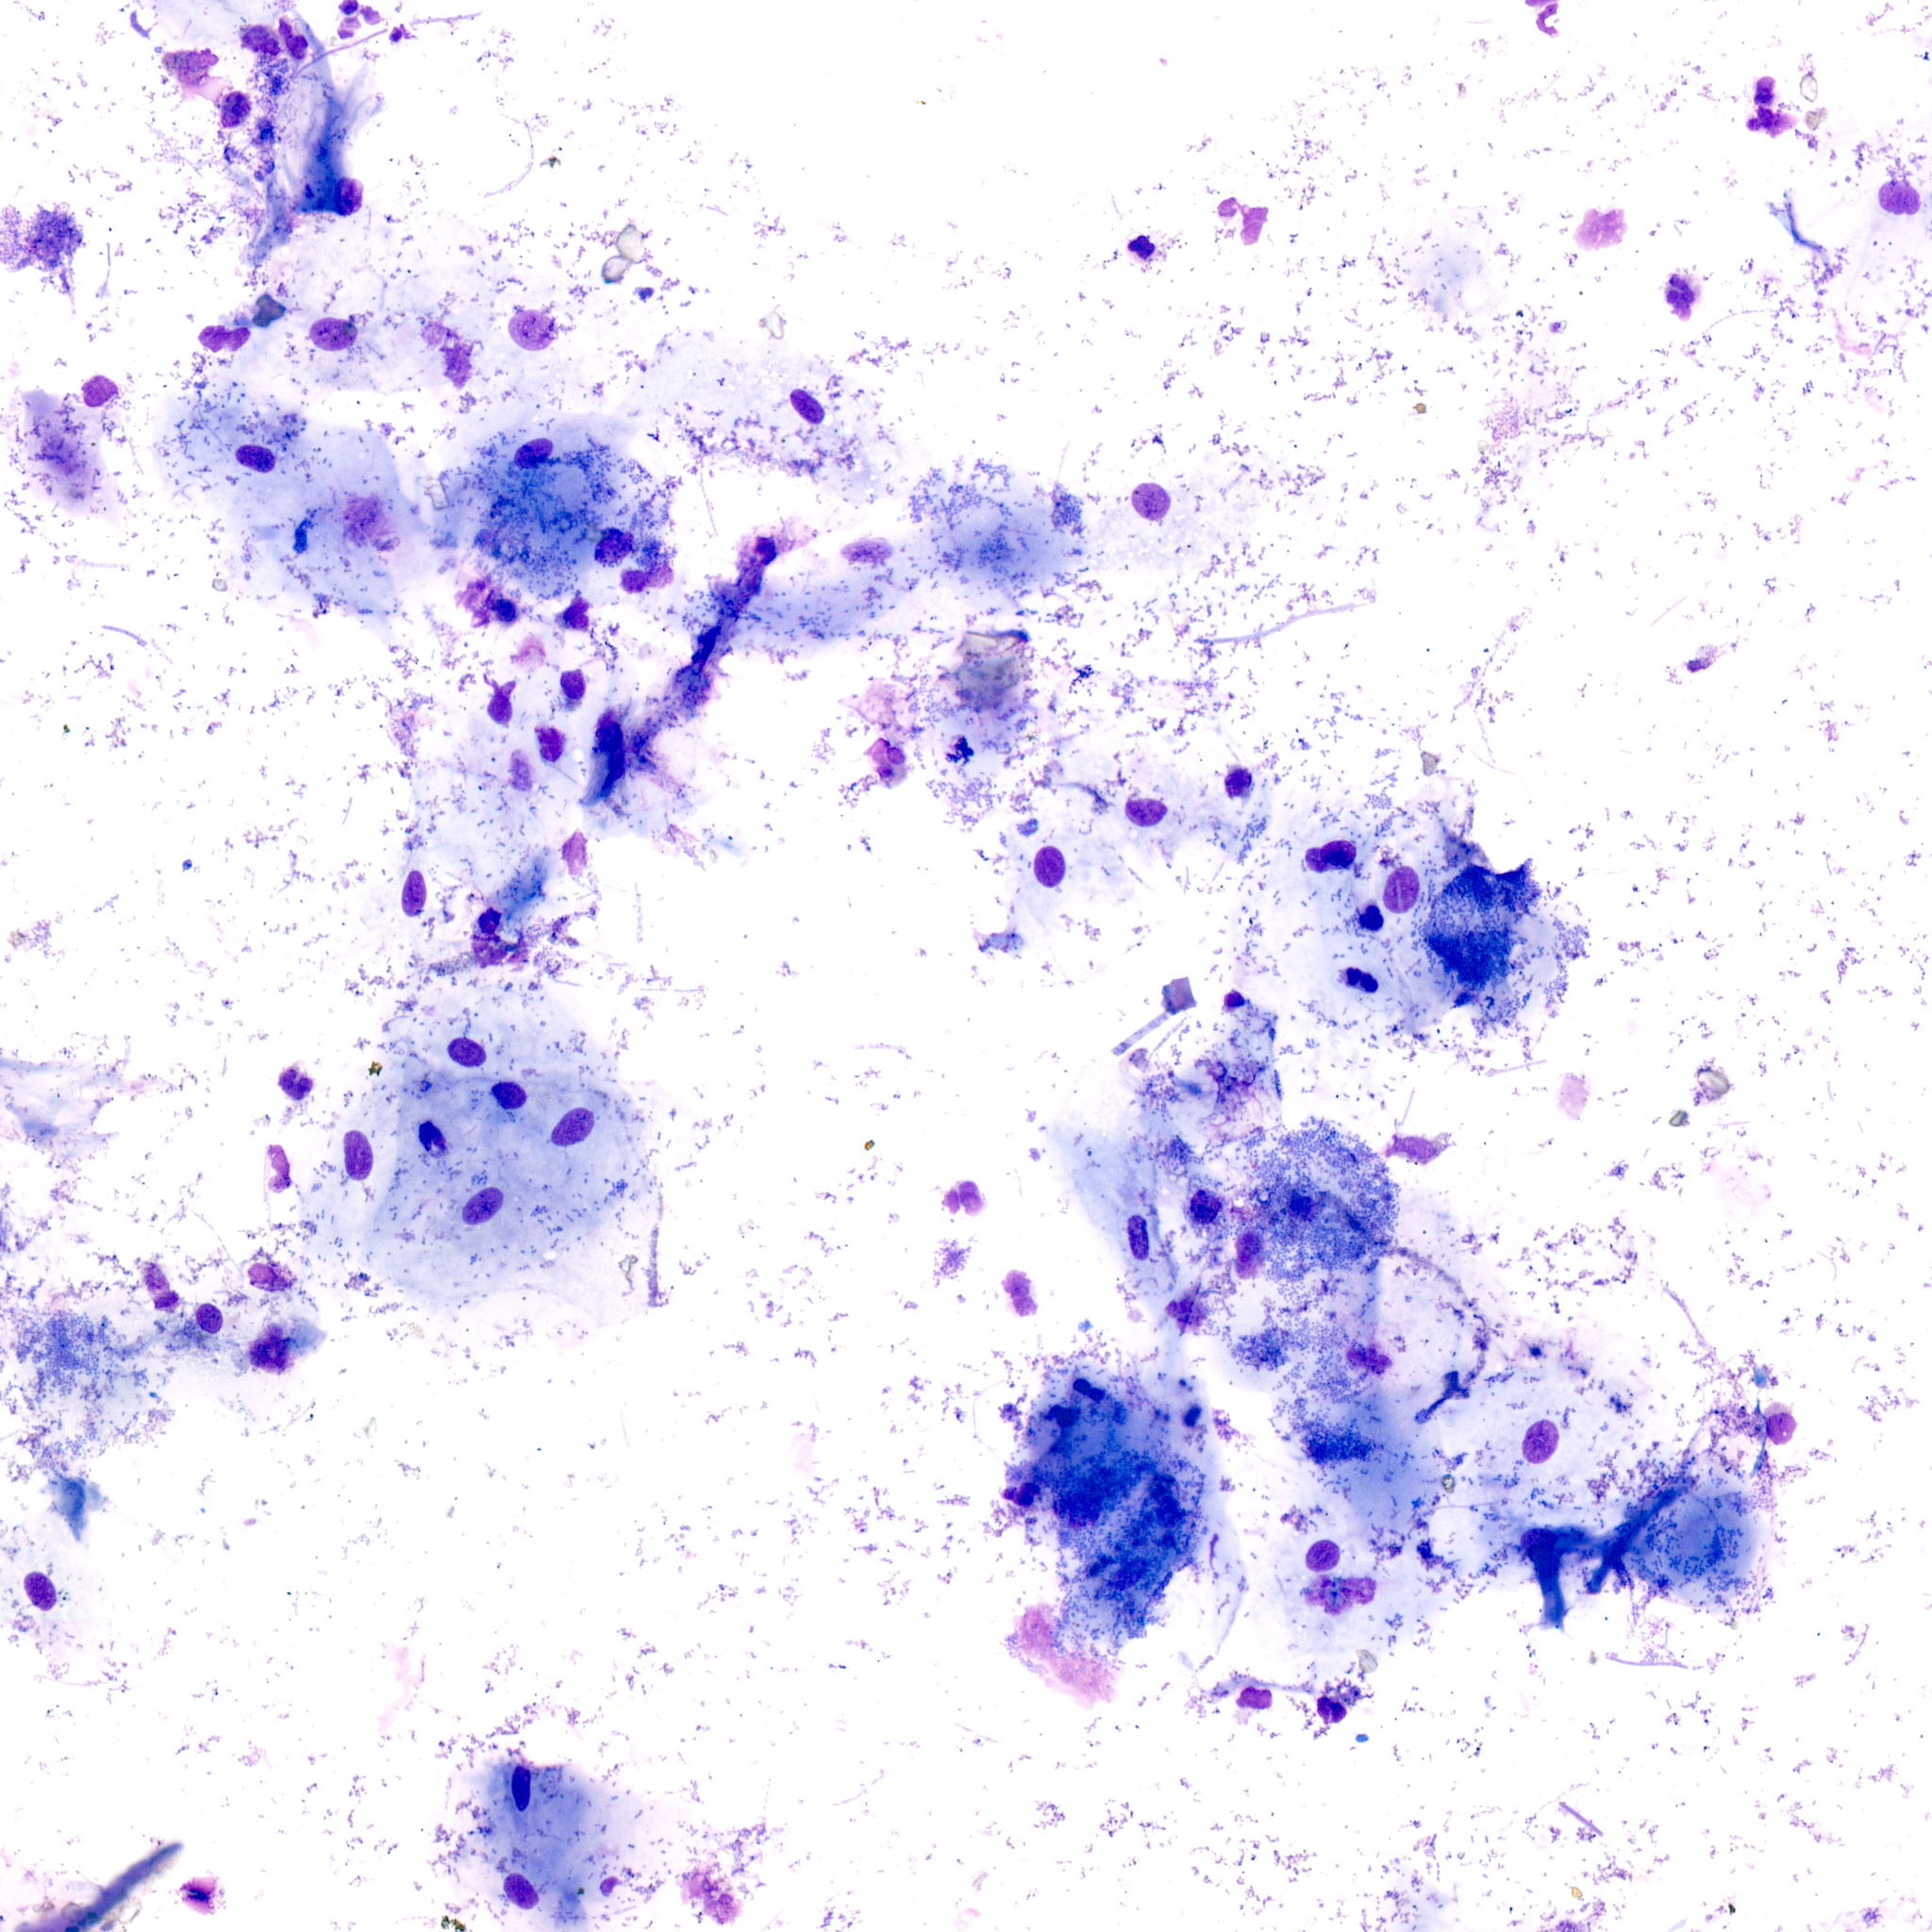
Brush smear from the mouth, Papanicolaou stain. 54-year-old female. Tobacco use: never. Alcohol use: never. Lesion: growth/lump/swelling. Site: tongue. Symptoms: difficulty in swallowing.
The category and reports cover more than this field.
Cytological category of the sample: II or III of IV, changes from mild to suspicious, short of a definite malignant diagnosis.
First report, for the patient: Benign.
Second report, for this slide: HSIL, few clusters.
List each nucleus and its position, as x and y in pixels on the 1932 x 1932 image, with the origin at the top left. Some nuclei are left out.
Nuclei: x=234, y=110; x=1899, y=198; x=533, y=330; x=333, y=333; x=237, y=339; x=100, y=391; x=807, y=407; x=533, y=453; x=255, y=458; x=1150, y=500; x=613, y=546; x=573, y=684; x=500, y=709; x=1146, y=811; x=1339, y=853; x=1049, y=866; x=1401, y=890; x=413, y=893; x=466, y=1051; x=508, y=1095; x=573, y=1126; x=432, y=1137; x=358, y=1155; x=482, y=1206; x=1138, y=1237; x=208, y=1318; x=270, y=1348; x=1369, y=1359; x=1541, y=1441; x=1323, y=1556; x=40, y=1591; x=521, y=1787; x=521, y=1891